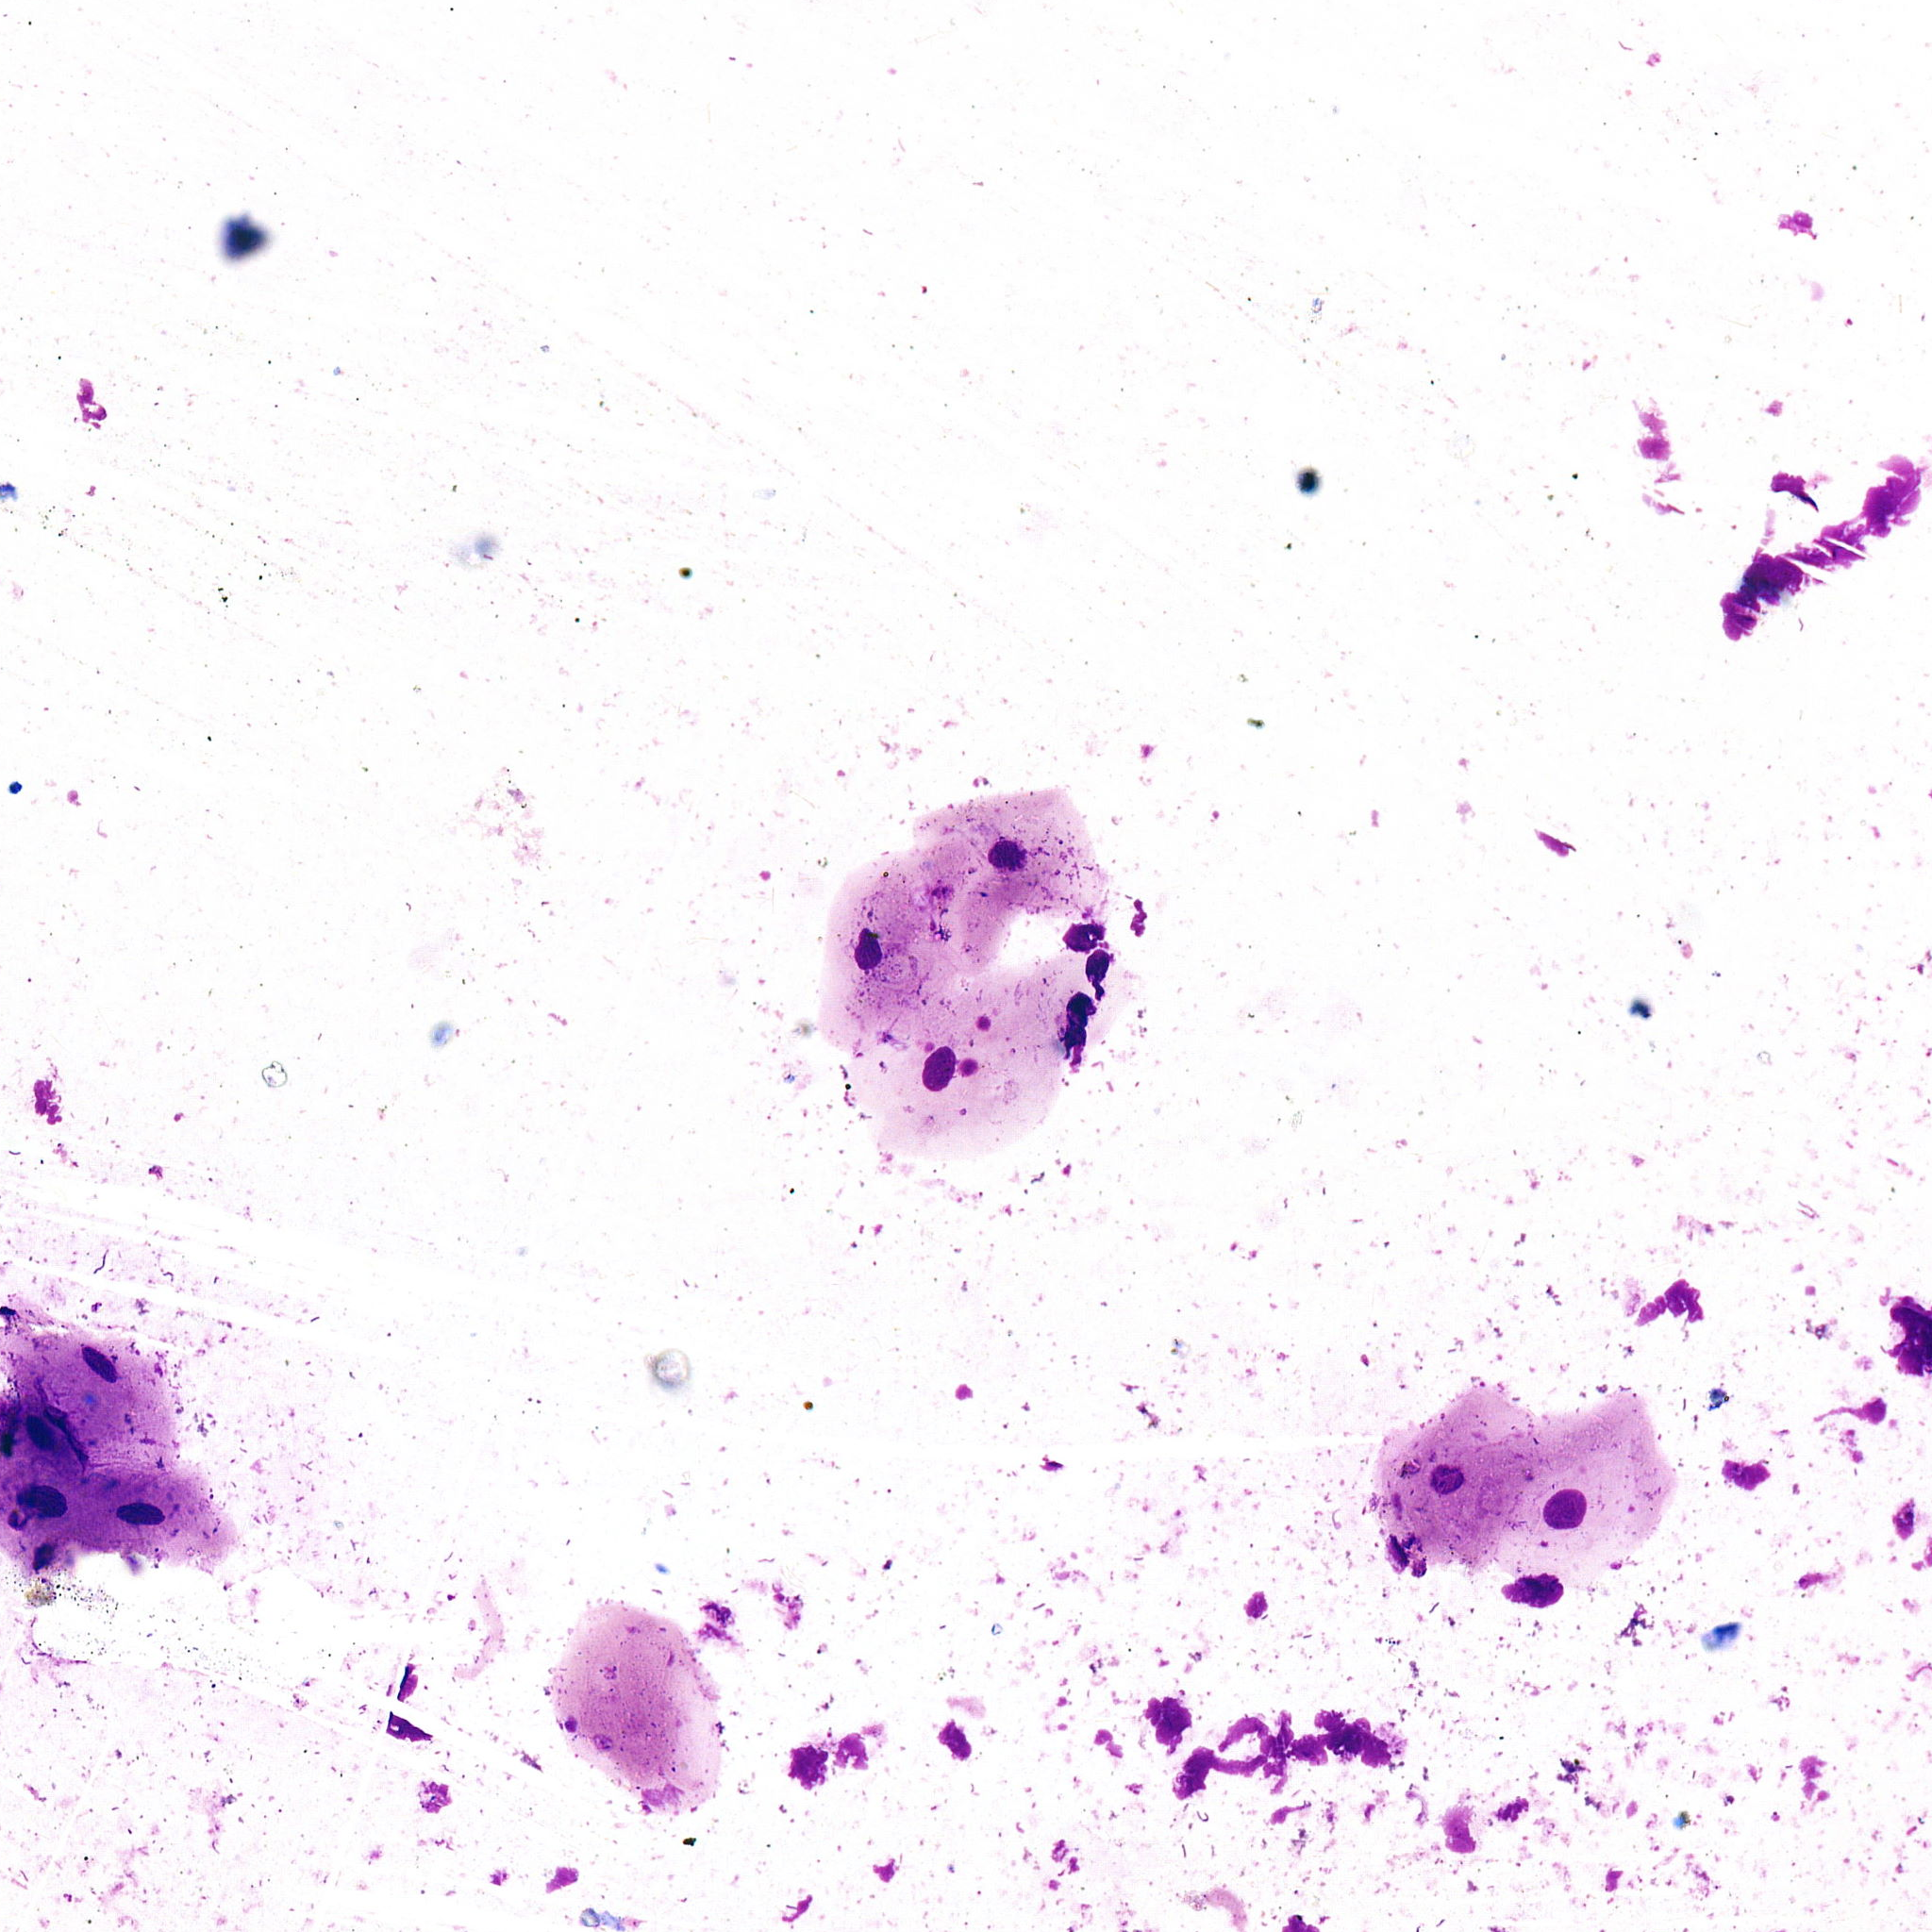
Cells brushed from the oral mucosa, MGG stain.
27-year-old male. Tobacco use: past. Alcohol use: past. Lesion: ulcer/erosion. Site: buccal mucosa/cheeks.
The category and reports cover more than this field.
Cytological category of the sample: I of IV, normal or benign squamous epithelial cells, no cytological atypia.
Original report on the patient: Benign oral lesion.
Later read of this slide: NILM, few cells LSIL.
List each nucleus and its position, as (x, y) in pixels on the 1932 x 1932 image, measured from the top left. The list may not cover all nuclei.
Nuclei: (1008, 856); (868, 949); (939, 1068); (99, 1364); (41, 1435); (1447, 1479); (42, 1502); (1565, 1509); (140, 1515)